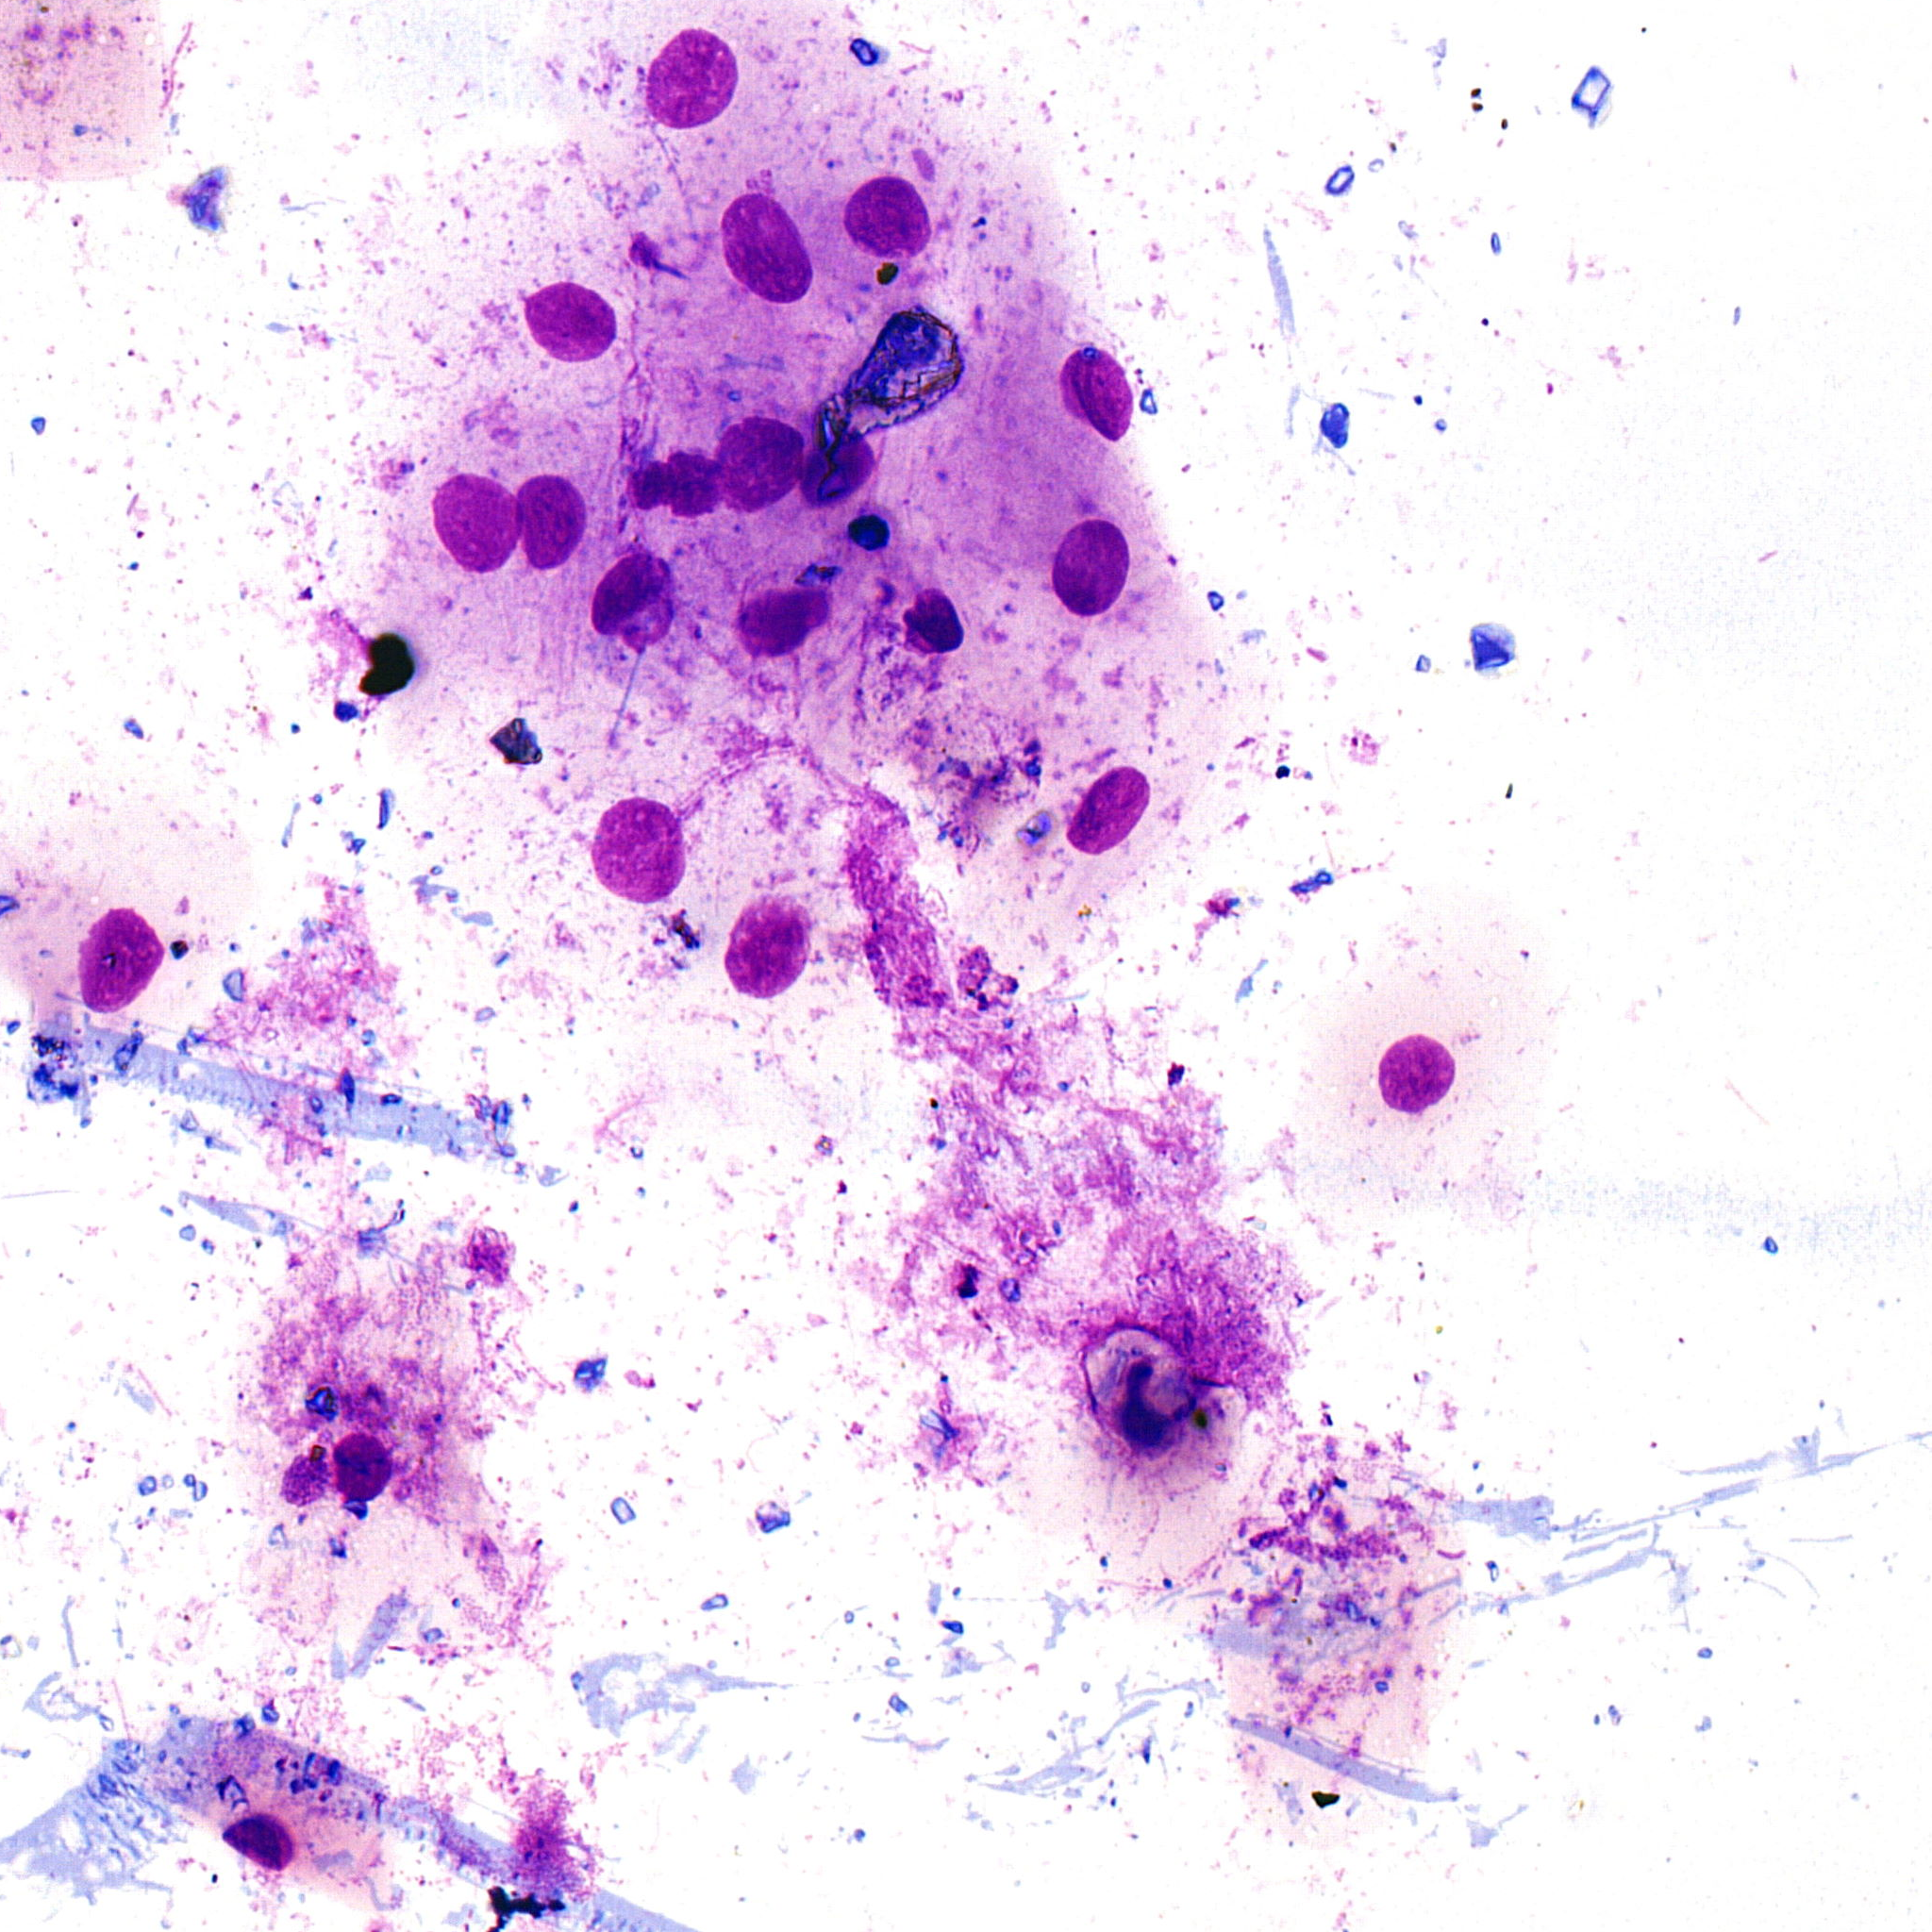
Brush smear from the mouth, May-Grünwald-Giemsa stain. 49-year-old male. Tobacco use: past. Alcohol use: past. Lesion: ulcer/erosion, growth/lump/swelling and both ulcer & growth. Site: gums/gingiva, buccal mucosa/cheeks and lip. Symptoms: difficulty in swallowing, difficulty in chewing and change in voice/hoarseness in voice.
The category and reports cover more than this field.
Sample category I (scale I to IV): normal or benign squamous epithelial cells, no cytological atypia.
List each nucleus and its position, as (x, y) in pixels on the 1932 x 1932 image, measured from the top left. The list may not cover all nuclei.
Nuclei: (691, 77); (887, 216); (766, 247); (569, 321); (760, 465); (554, 522); (475, 522); (1090, 566); (631, 595); (936, 619); (783, 622); (1108, 810); (639, 850); (119, 959); (362, 1463); (259, 1844)
First report, for the patient: Normal.
Second report, for this slide: Normal.